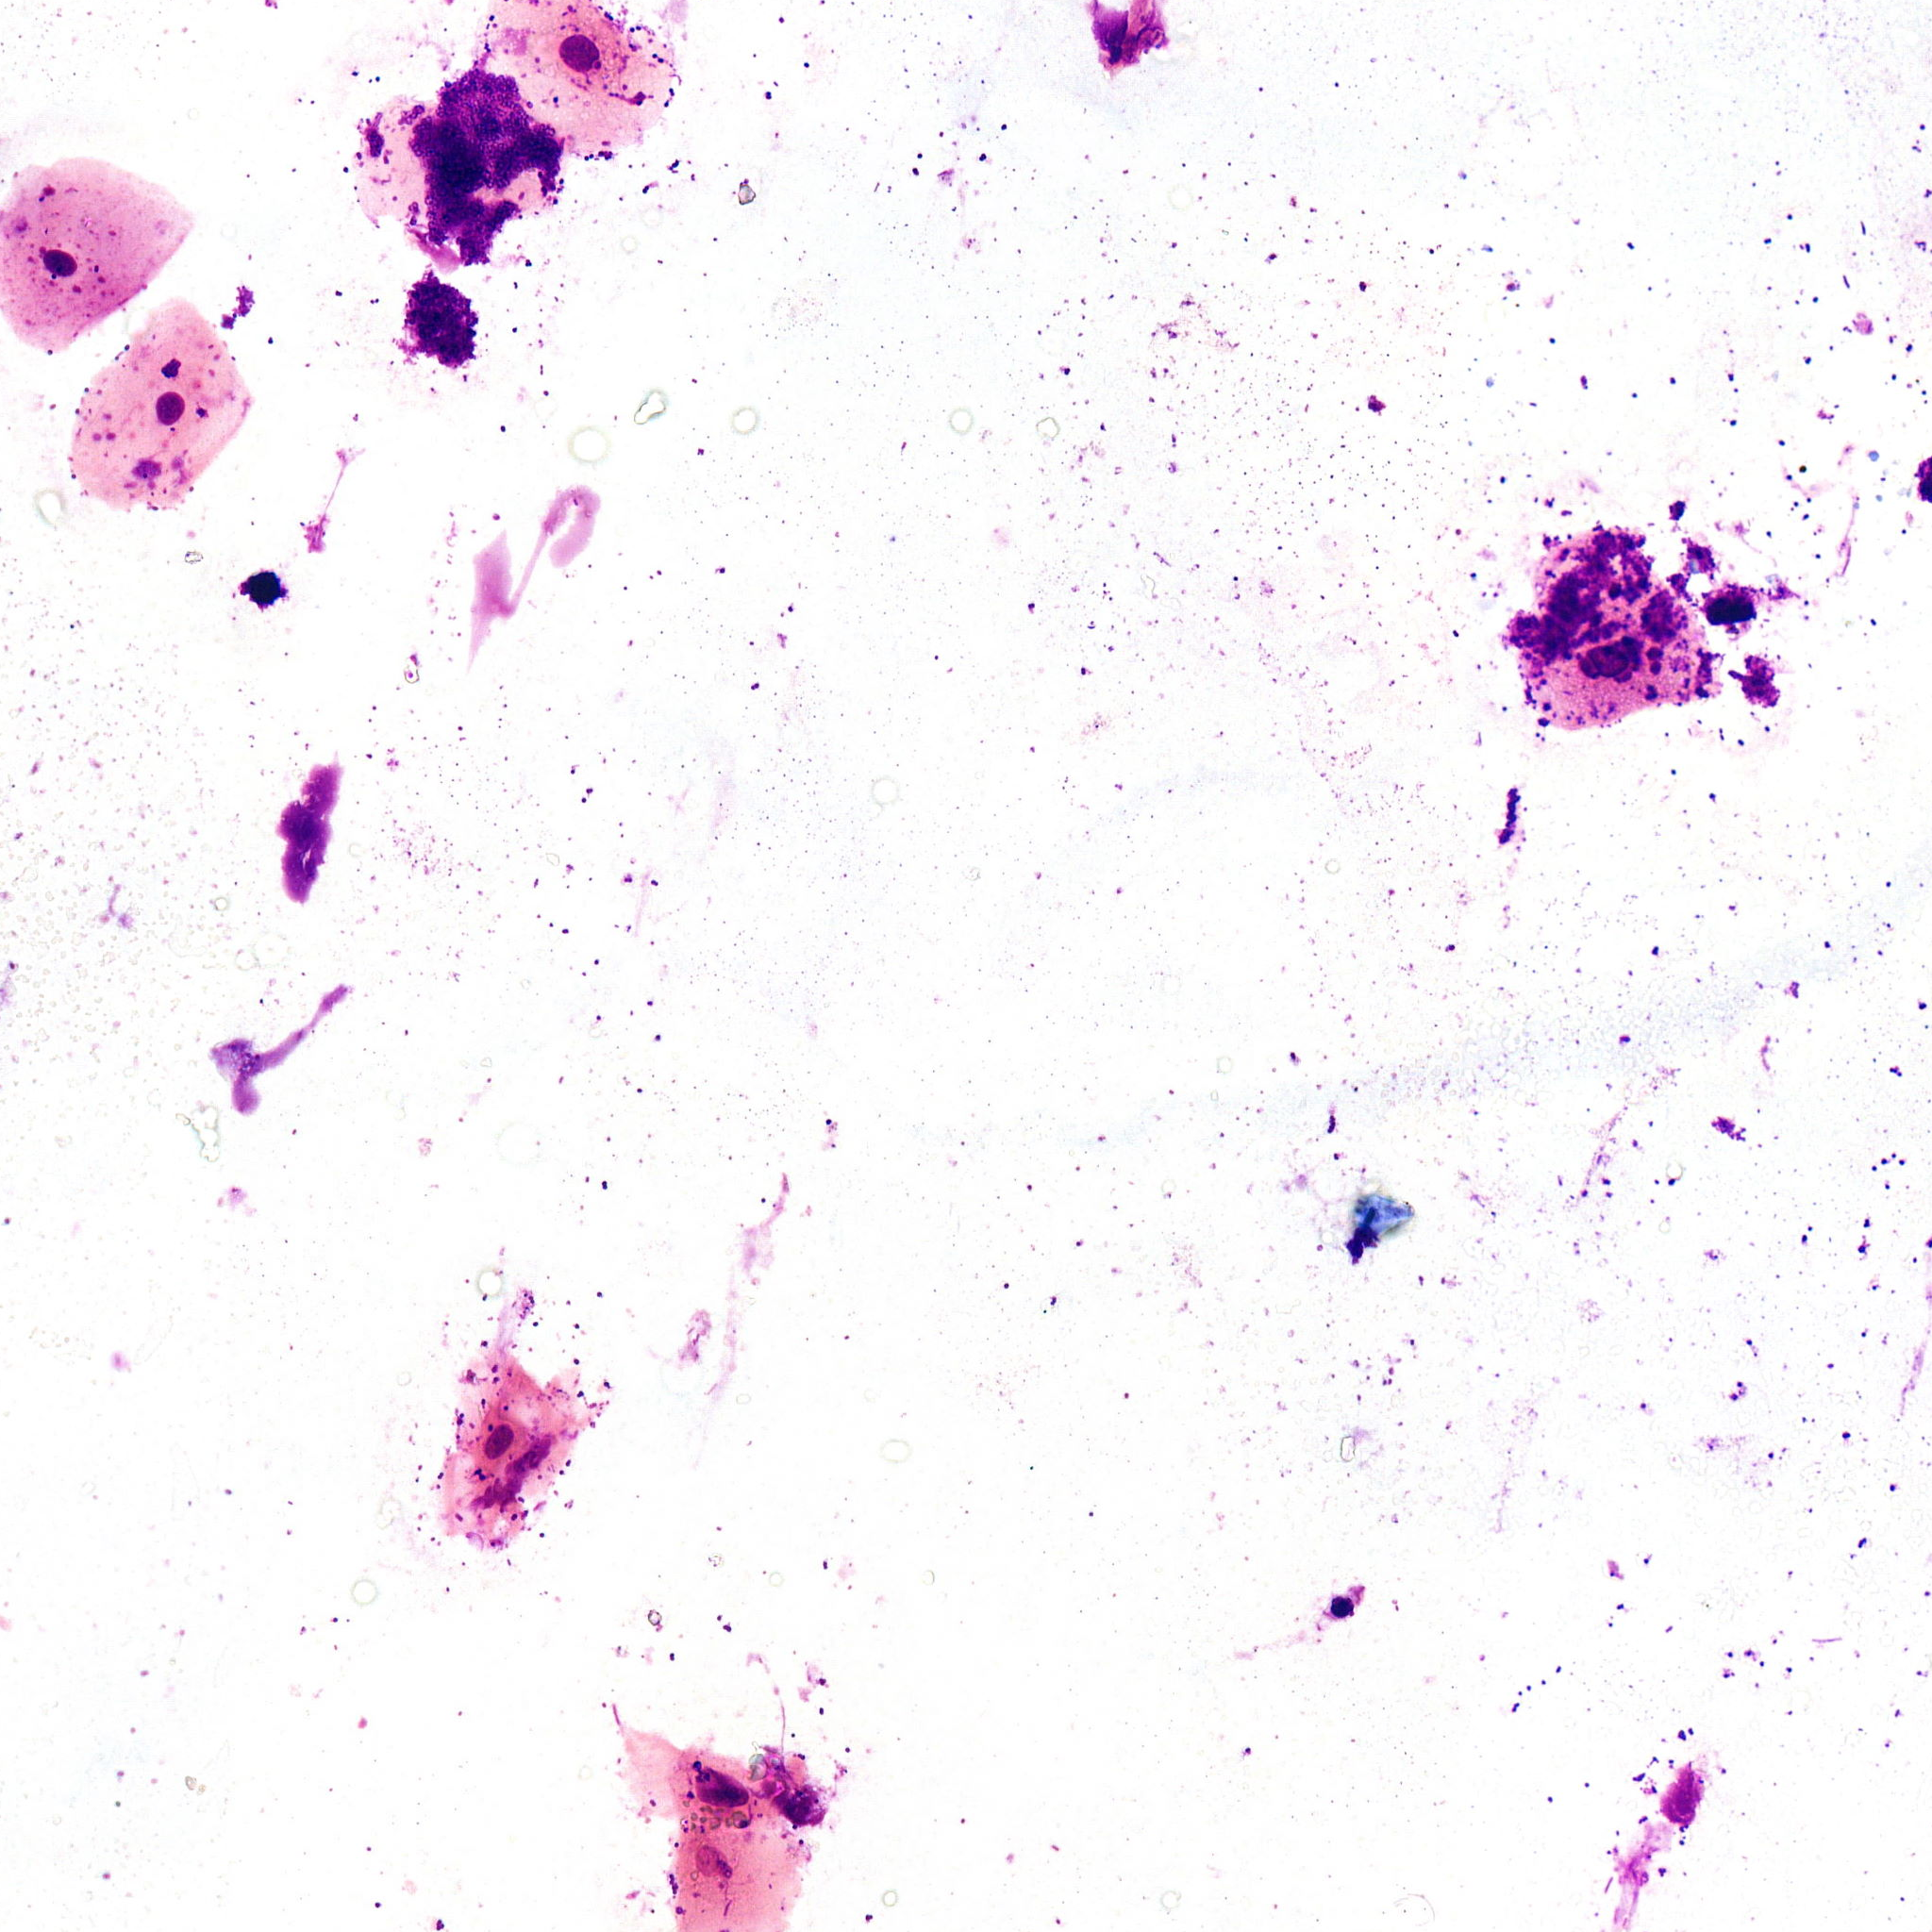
Cells brushed from the oral mucosa, May-Grünwald-Giemsa stain.
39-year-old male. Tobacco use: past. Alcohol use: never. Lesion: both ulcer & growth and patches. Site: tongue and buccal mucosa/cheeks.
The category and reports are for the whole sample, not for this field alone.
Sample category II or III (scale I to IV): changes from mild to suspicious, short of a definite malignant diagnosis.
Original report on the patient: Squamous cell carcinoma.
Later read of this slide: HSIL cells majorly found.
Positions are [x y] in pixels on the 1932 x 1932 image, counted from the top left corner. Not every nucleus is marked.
Nuclei: [579 53]; [58 262]; [170 408]; [1605 661]; [499 1440]; [722 1788]; [711 1861]